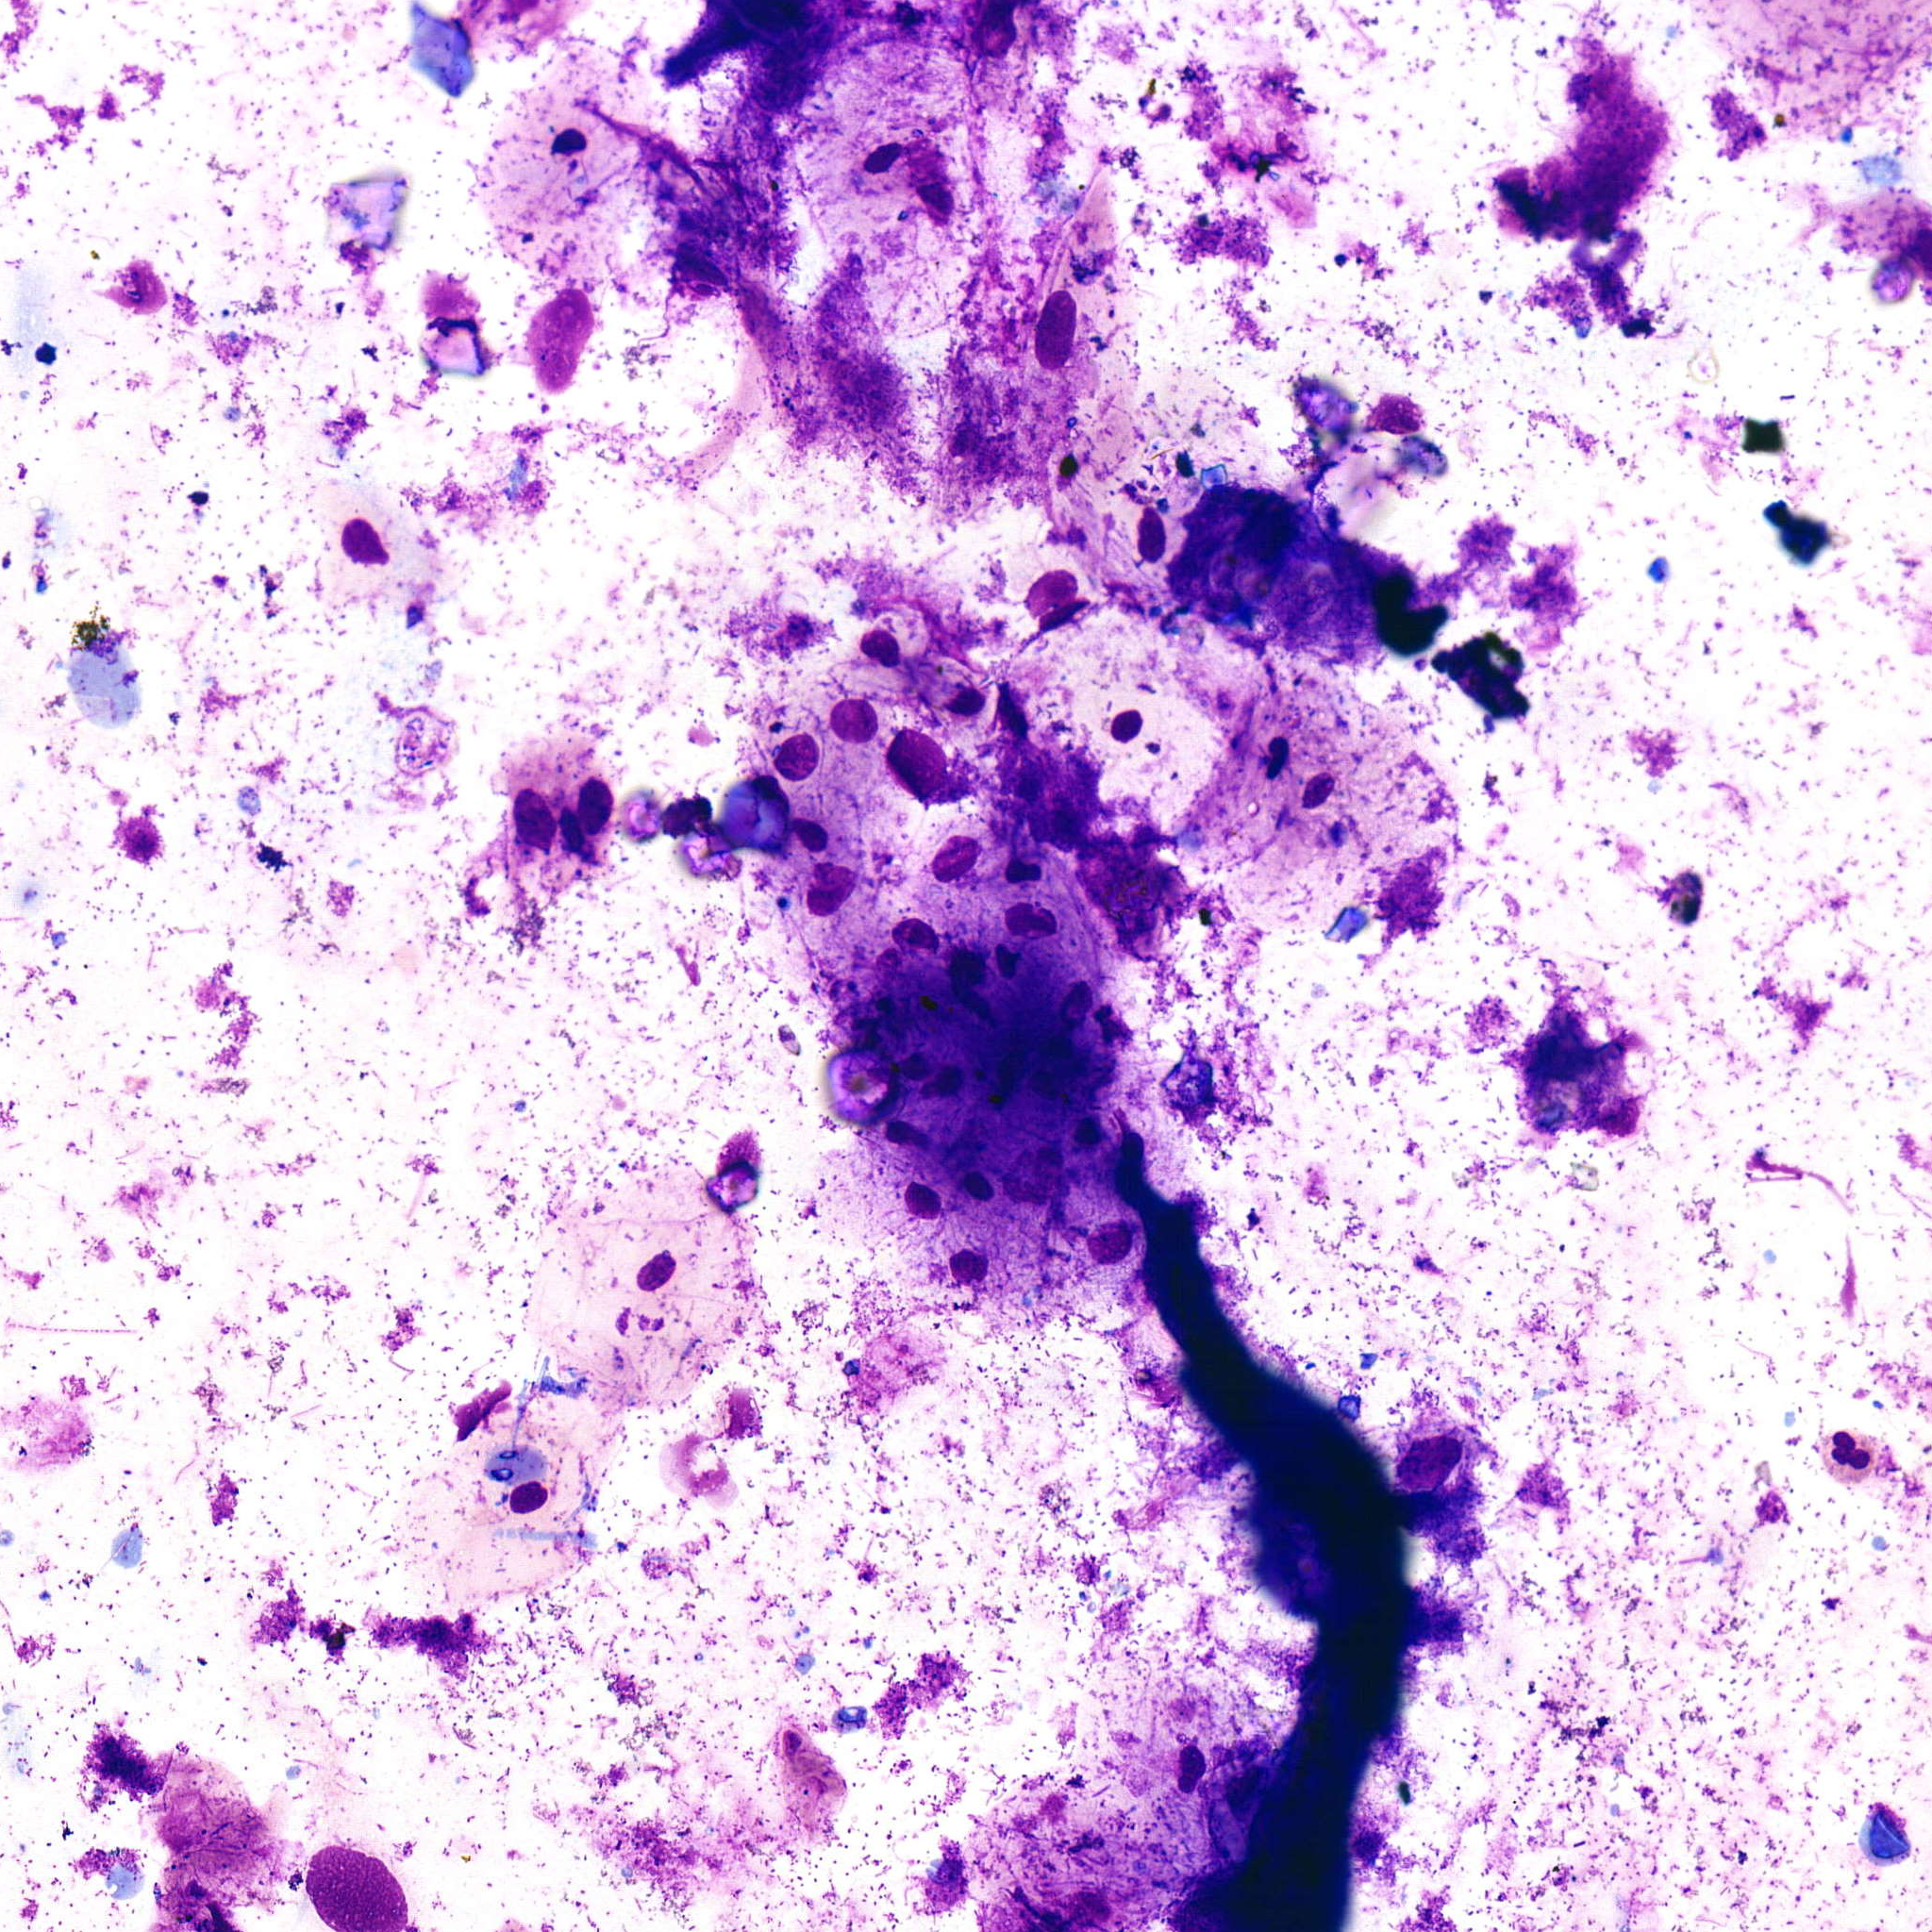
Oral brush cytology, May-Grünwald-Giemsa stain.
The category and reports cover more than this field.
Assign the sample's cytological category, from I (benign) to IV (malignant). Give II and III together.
Category IV: malignant cells with marked atypia.
Original report on the patient: Squamous cell carcinoma.
Later read of this slide: Cell quantity scant; SCC.
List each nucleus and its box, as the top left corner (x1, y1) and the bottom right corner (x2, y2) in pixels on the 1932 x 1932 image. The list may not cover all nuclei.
Nuclei: x1=1033, y1=291, x2=1076, y2=369; x1=1139, y1=508, x2=1164, y2=562; x1=829, y1=698, x2=877, y2=742; x1=773, y1=732, x2=819, y2=781; x1=890, y1=728, x2=943, y2=801; x1=1304, y1=774, x2=1335, y2=808; x1=575, y1=777, x2=613, y2=836; x1=512, y1=789, x2=557, y2=851; x1=930, y1=835, x2=978, y2=881; x1=806, y1=864, x2=856, y2=915; x1=1006, y1=904, x2=1058, y2=937; x1=905, y1=1184, x2=940, y2=1218; x1=1087, y1=1223, x2=1133, y2=1263; x1=950, y1=1251, x2=988, y2=1286; x1=636, y1=1251, x2=676, y2=1291; x1=1397, y1=1438, x2=1461, y2=1492; x1=508, y1=1480, x2=548, y2=1514